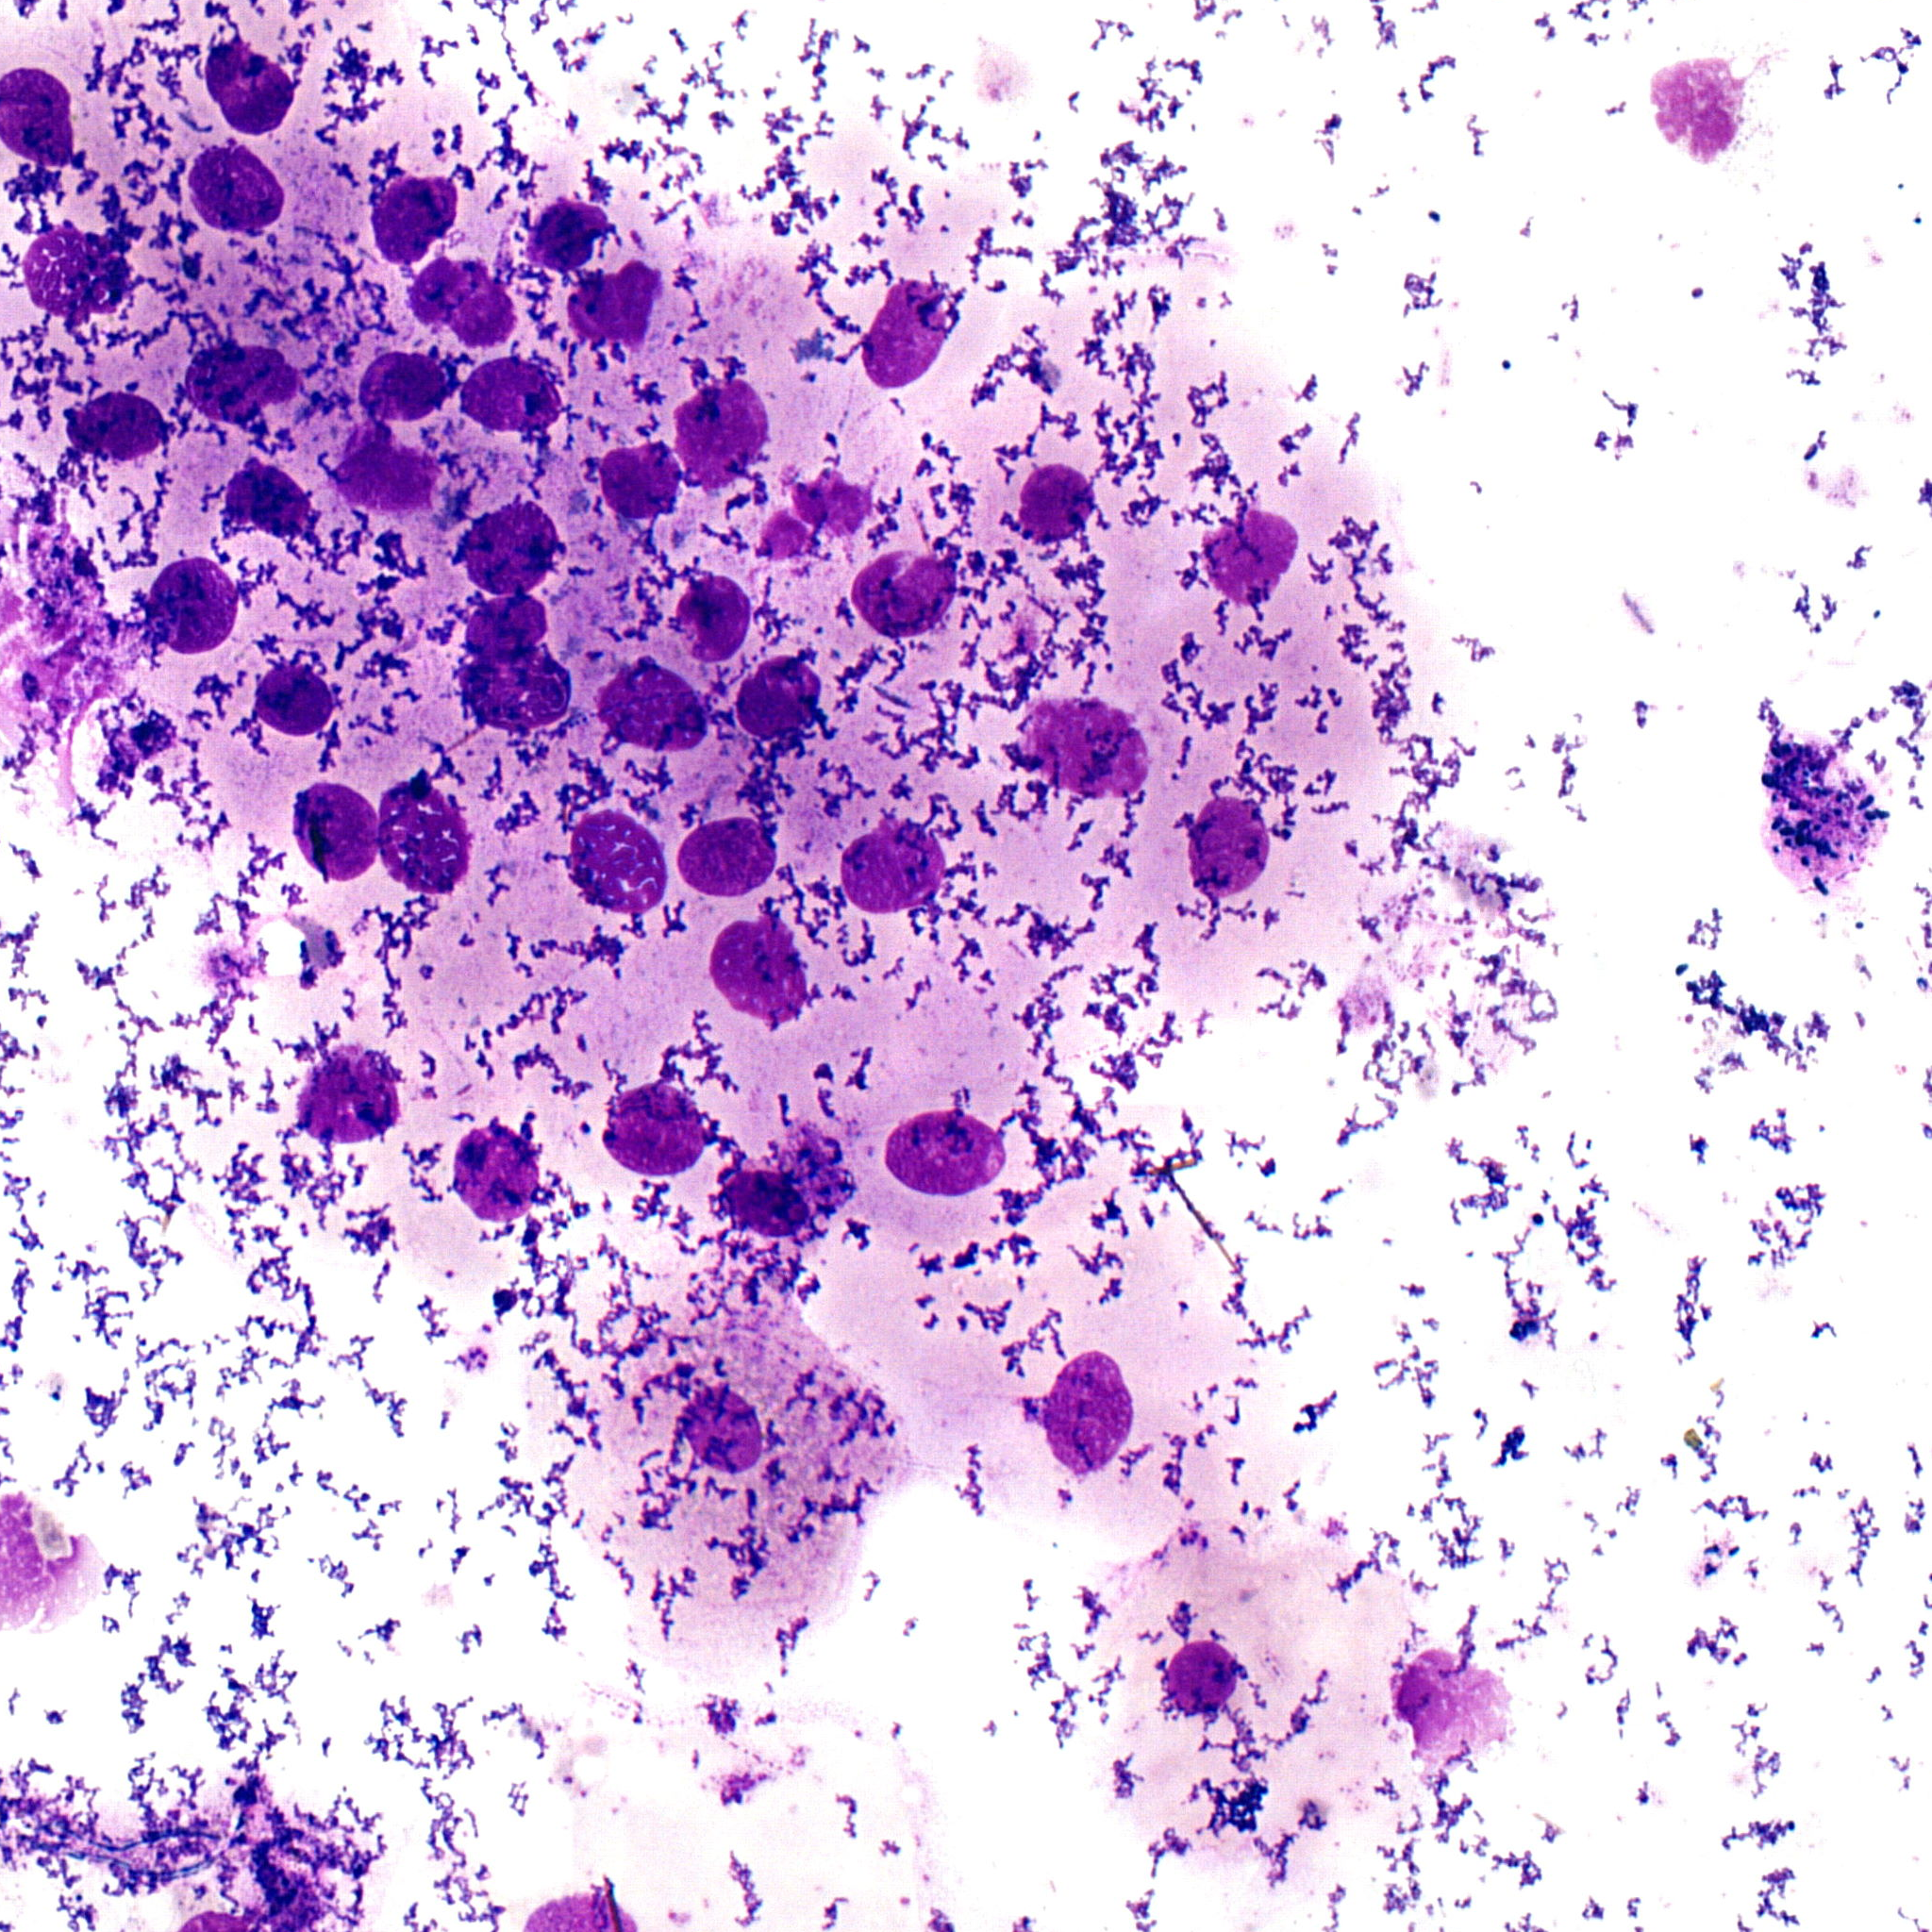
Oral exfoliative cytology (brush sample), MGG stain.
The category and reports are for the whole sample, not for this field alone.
The sample was graded category II or III on a scale from I to IV: changes from mild to suspicious, short of a definite malignant diagnosis.
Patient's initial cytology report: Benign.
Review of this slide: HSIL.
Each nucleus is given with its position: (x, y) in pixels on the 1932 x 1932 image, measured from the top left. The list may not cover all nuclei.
Nuclei: (250, 86); (236, 188); (413, 218); (569, 234); (462, 301); (614, 302); (904, 334); (241, 383); (404, 386); (512, 394); (118, 426); (721, 434); (639, 481); (268, 498); (1056, 503); (509, 548); (1249, 556); (902, 593); (192, 605); (712, 617); (506, 626); (514, 687); (777, 696); (294, 698); (651, 703); (1085, 747); (335, 832); (1229, 845); (725, 856); (616, 861); (892, 865); (758, 970); (654, 1131); (943, 1150); (766, 1202); (1088, 1412); (720, 1428); (1201, 1676)